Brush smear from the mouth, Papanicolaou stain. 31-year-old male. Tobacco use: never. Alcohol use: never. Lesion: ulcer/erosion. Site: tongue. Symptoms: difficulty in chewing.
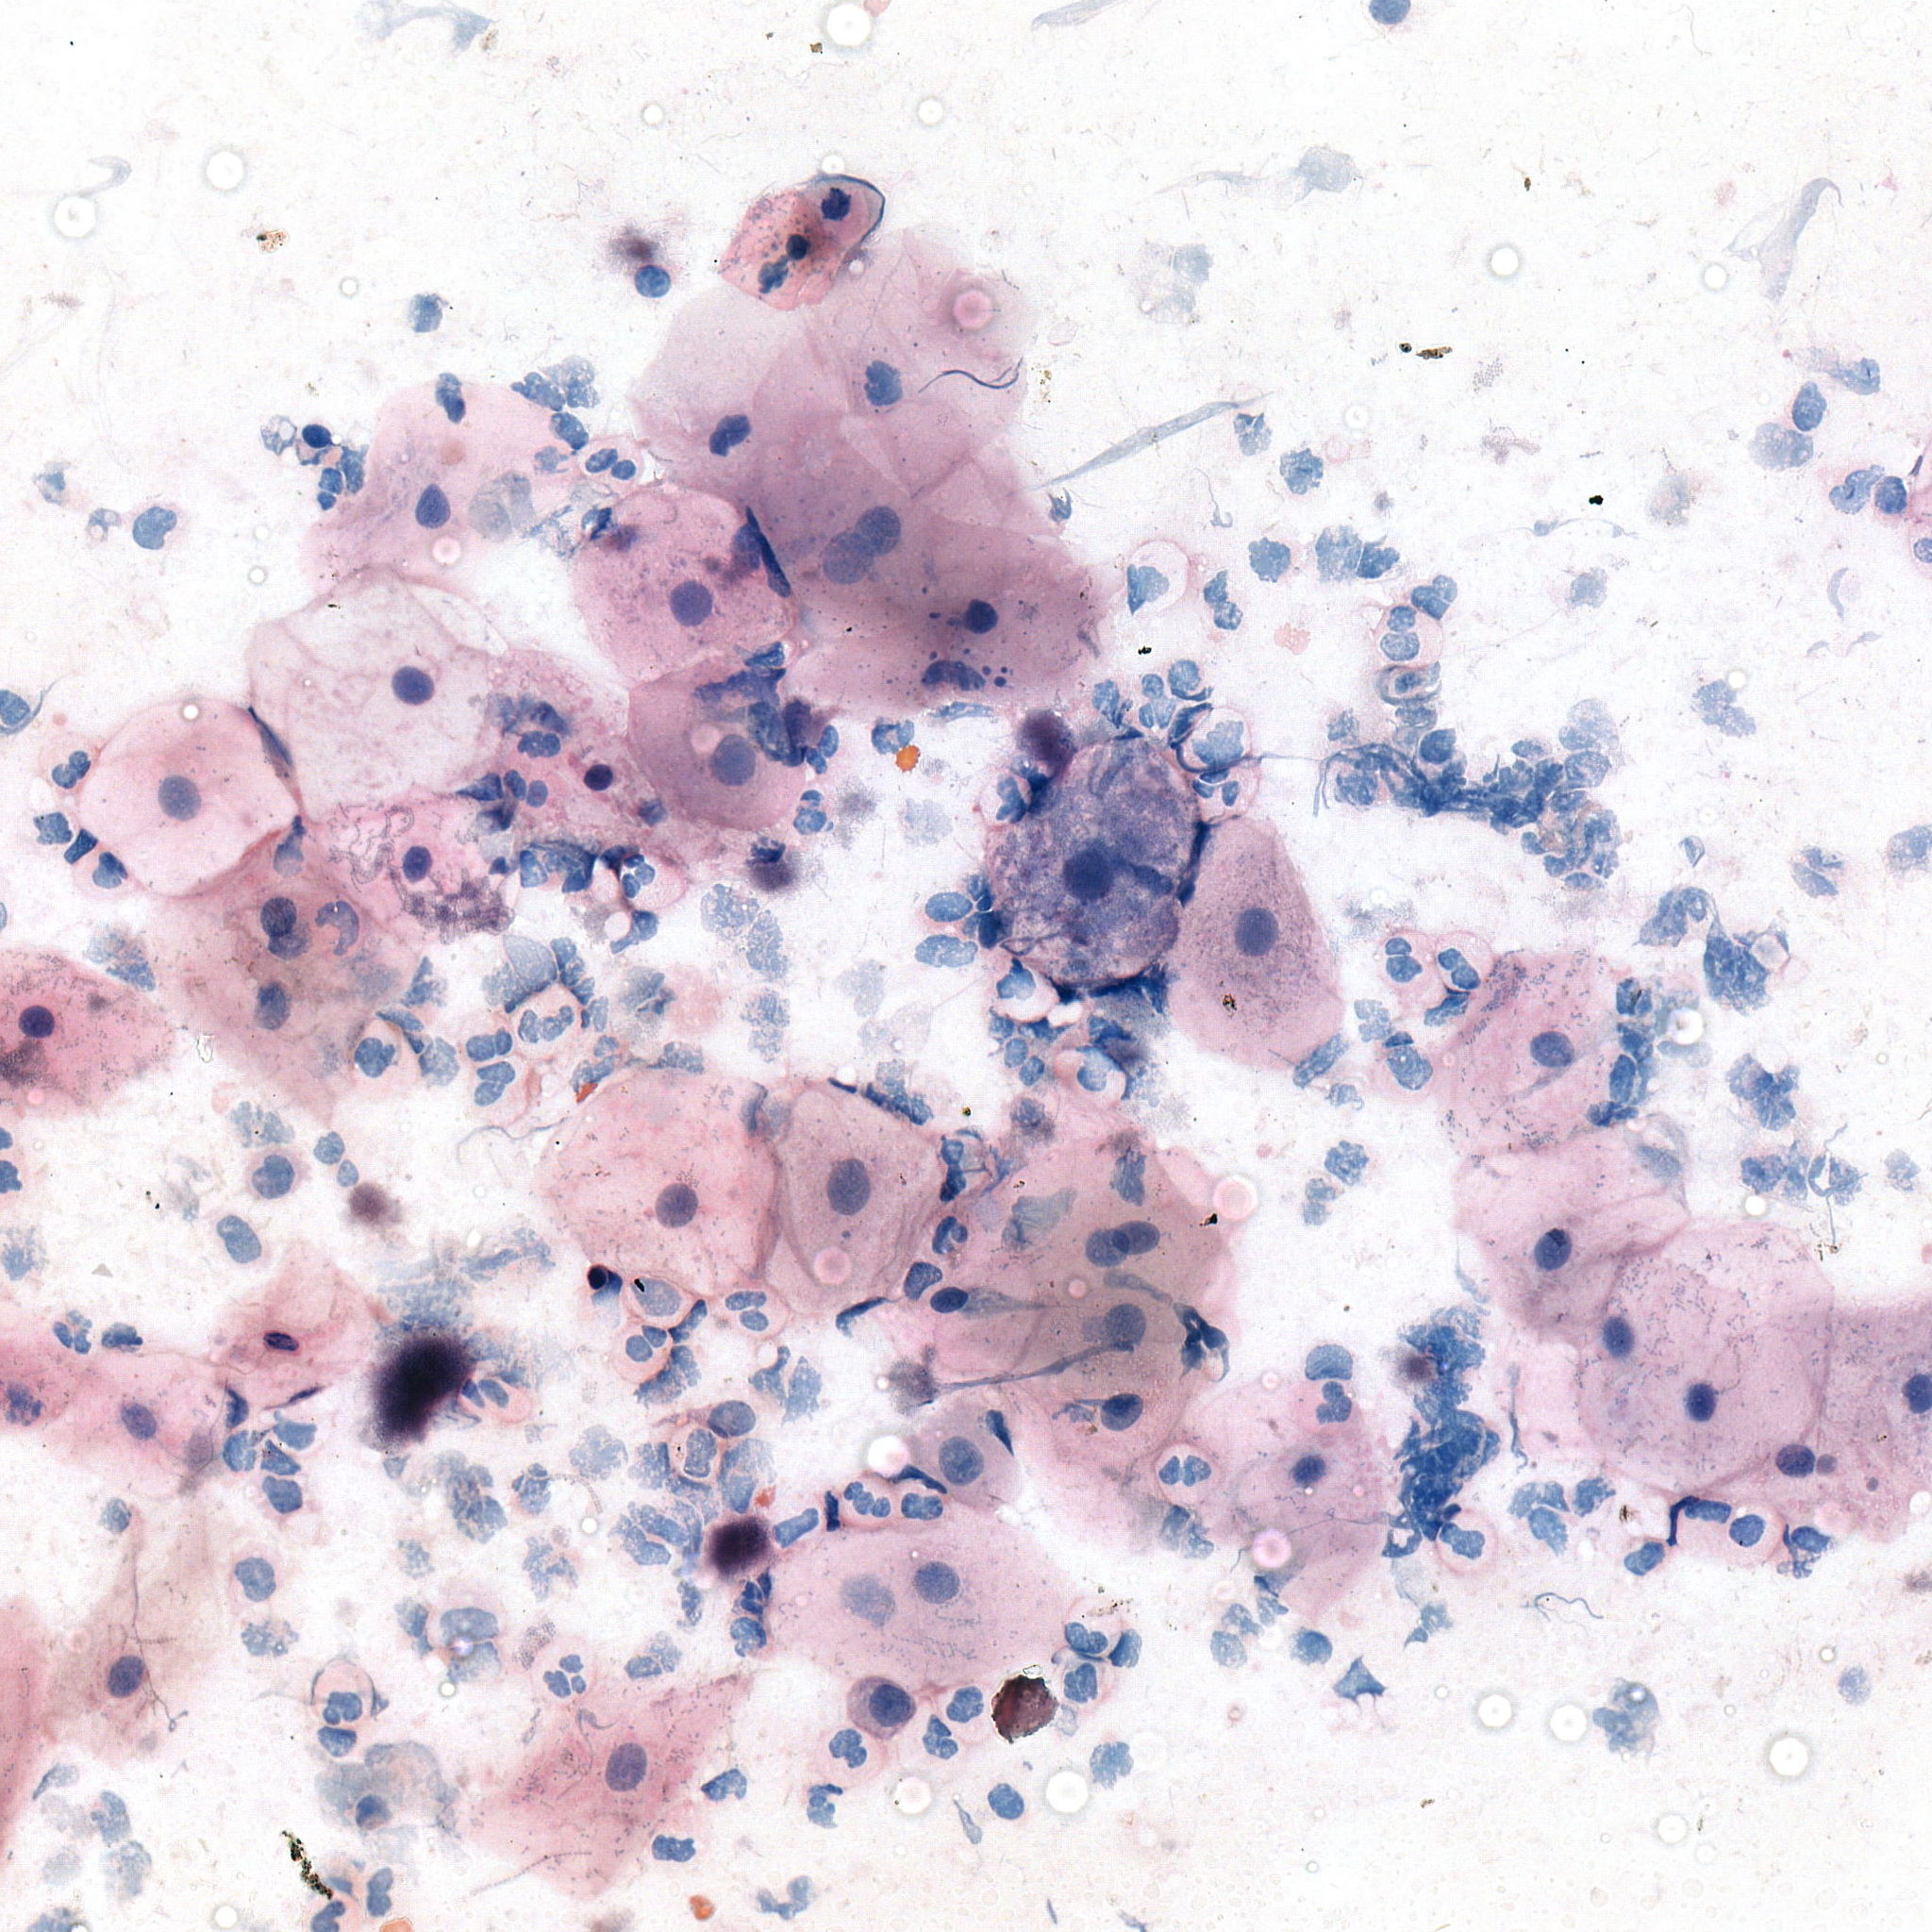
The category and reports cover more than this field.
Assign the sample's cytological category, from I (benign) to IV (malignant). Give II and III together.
Category II or III: mild changes up to atypical or suspicious cells, not definitely malignant.
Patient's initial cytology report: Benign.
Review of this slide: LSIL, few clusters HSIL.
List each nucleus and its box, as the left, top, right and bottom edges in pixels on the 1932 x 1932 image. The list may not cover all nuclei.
Nuclei: left=786, top=236, right=807, bottom=259; left=635, top=266, right=670, bottom=298; left=865, top=361, right=903, bottom=407; left=718, top=415, right=749, bottom=445; left=417, top=486, right=450, bottom=527; left=855, top=506, right=900, bottom=556; left=823, top=531, right=874, bottom=583; left=670, top=580, right=712, bottom=625; left=966, top=599, right=997, bottom=633; left=392, top=666, right=433, bottom=705; left=714, top=736, right=757, bottom=784; left=584, top=765, right=610, bottom=790; left=504, top=771, right=525, bottom=799; left=527, top=780, right=547, bottom=807; left=158, top=775, right=200, bottom=820; left=405, top=846, right=432, bottom=882; left=1063, top=849, right=1112, bottom=901; left=260, top=899, right=295, bottom=938; left=1235, top=907, right=1278, bottom=956; left=256, top=983, right=291, bottom=1029; left=19, top=1006, right=54, bottom=1038; left=1530, top=1031, right=1574, bottom=1067; left=826, top=1158, right=870, bottom=1215; left=655, top=1183, right=698, bottom=1227; left=1113, top=1222, right=1158, bottom=1255; left=1534, top=1228, right=1571, bottom=1270; left=931, top=1288, right=968, bottom=1312; left=1108, top=1305, right=1145, bottom=1347; left=1602, top=1316, right=1634, bottom=1357; left=1903, top=1374, right=1931, bottom=1413; left=1684, top=1382, right=1717, bottom=1422; left=5, top=1382, right=42, bottom=1424; left=1103, top=1395, right=1141, bottom=1430; left=122, top=1402, right=154, bottom=1440; left=1775, top=1444, right=1815, bottom=1476; left=941, top=1438, right=981, bottom=1486; left=1294, top=1457, right=1324, bottom=1485; left=1729, top=1515, right=1764, bottom=1547; left=1790, top=1527, right=1827, bottom=1551; left=235, top=1558, right=273, bottom=1600; left=913, top=1561, right=959, bottom=1603; left=107, top=1655, right=145, bottom=1697; left=606, top=1742, right=646, bottom=1790